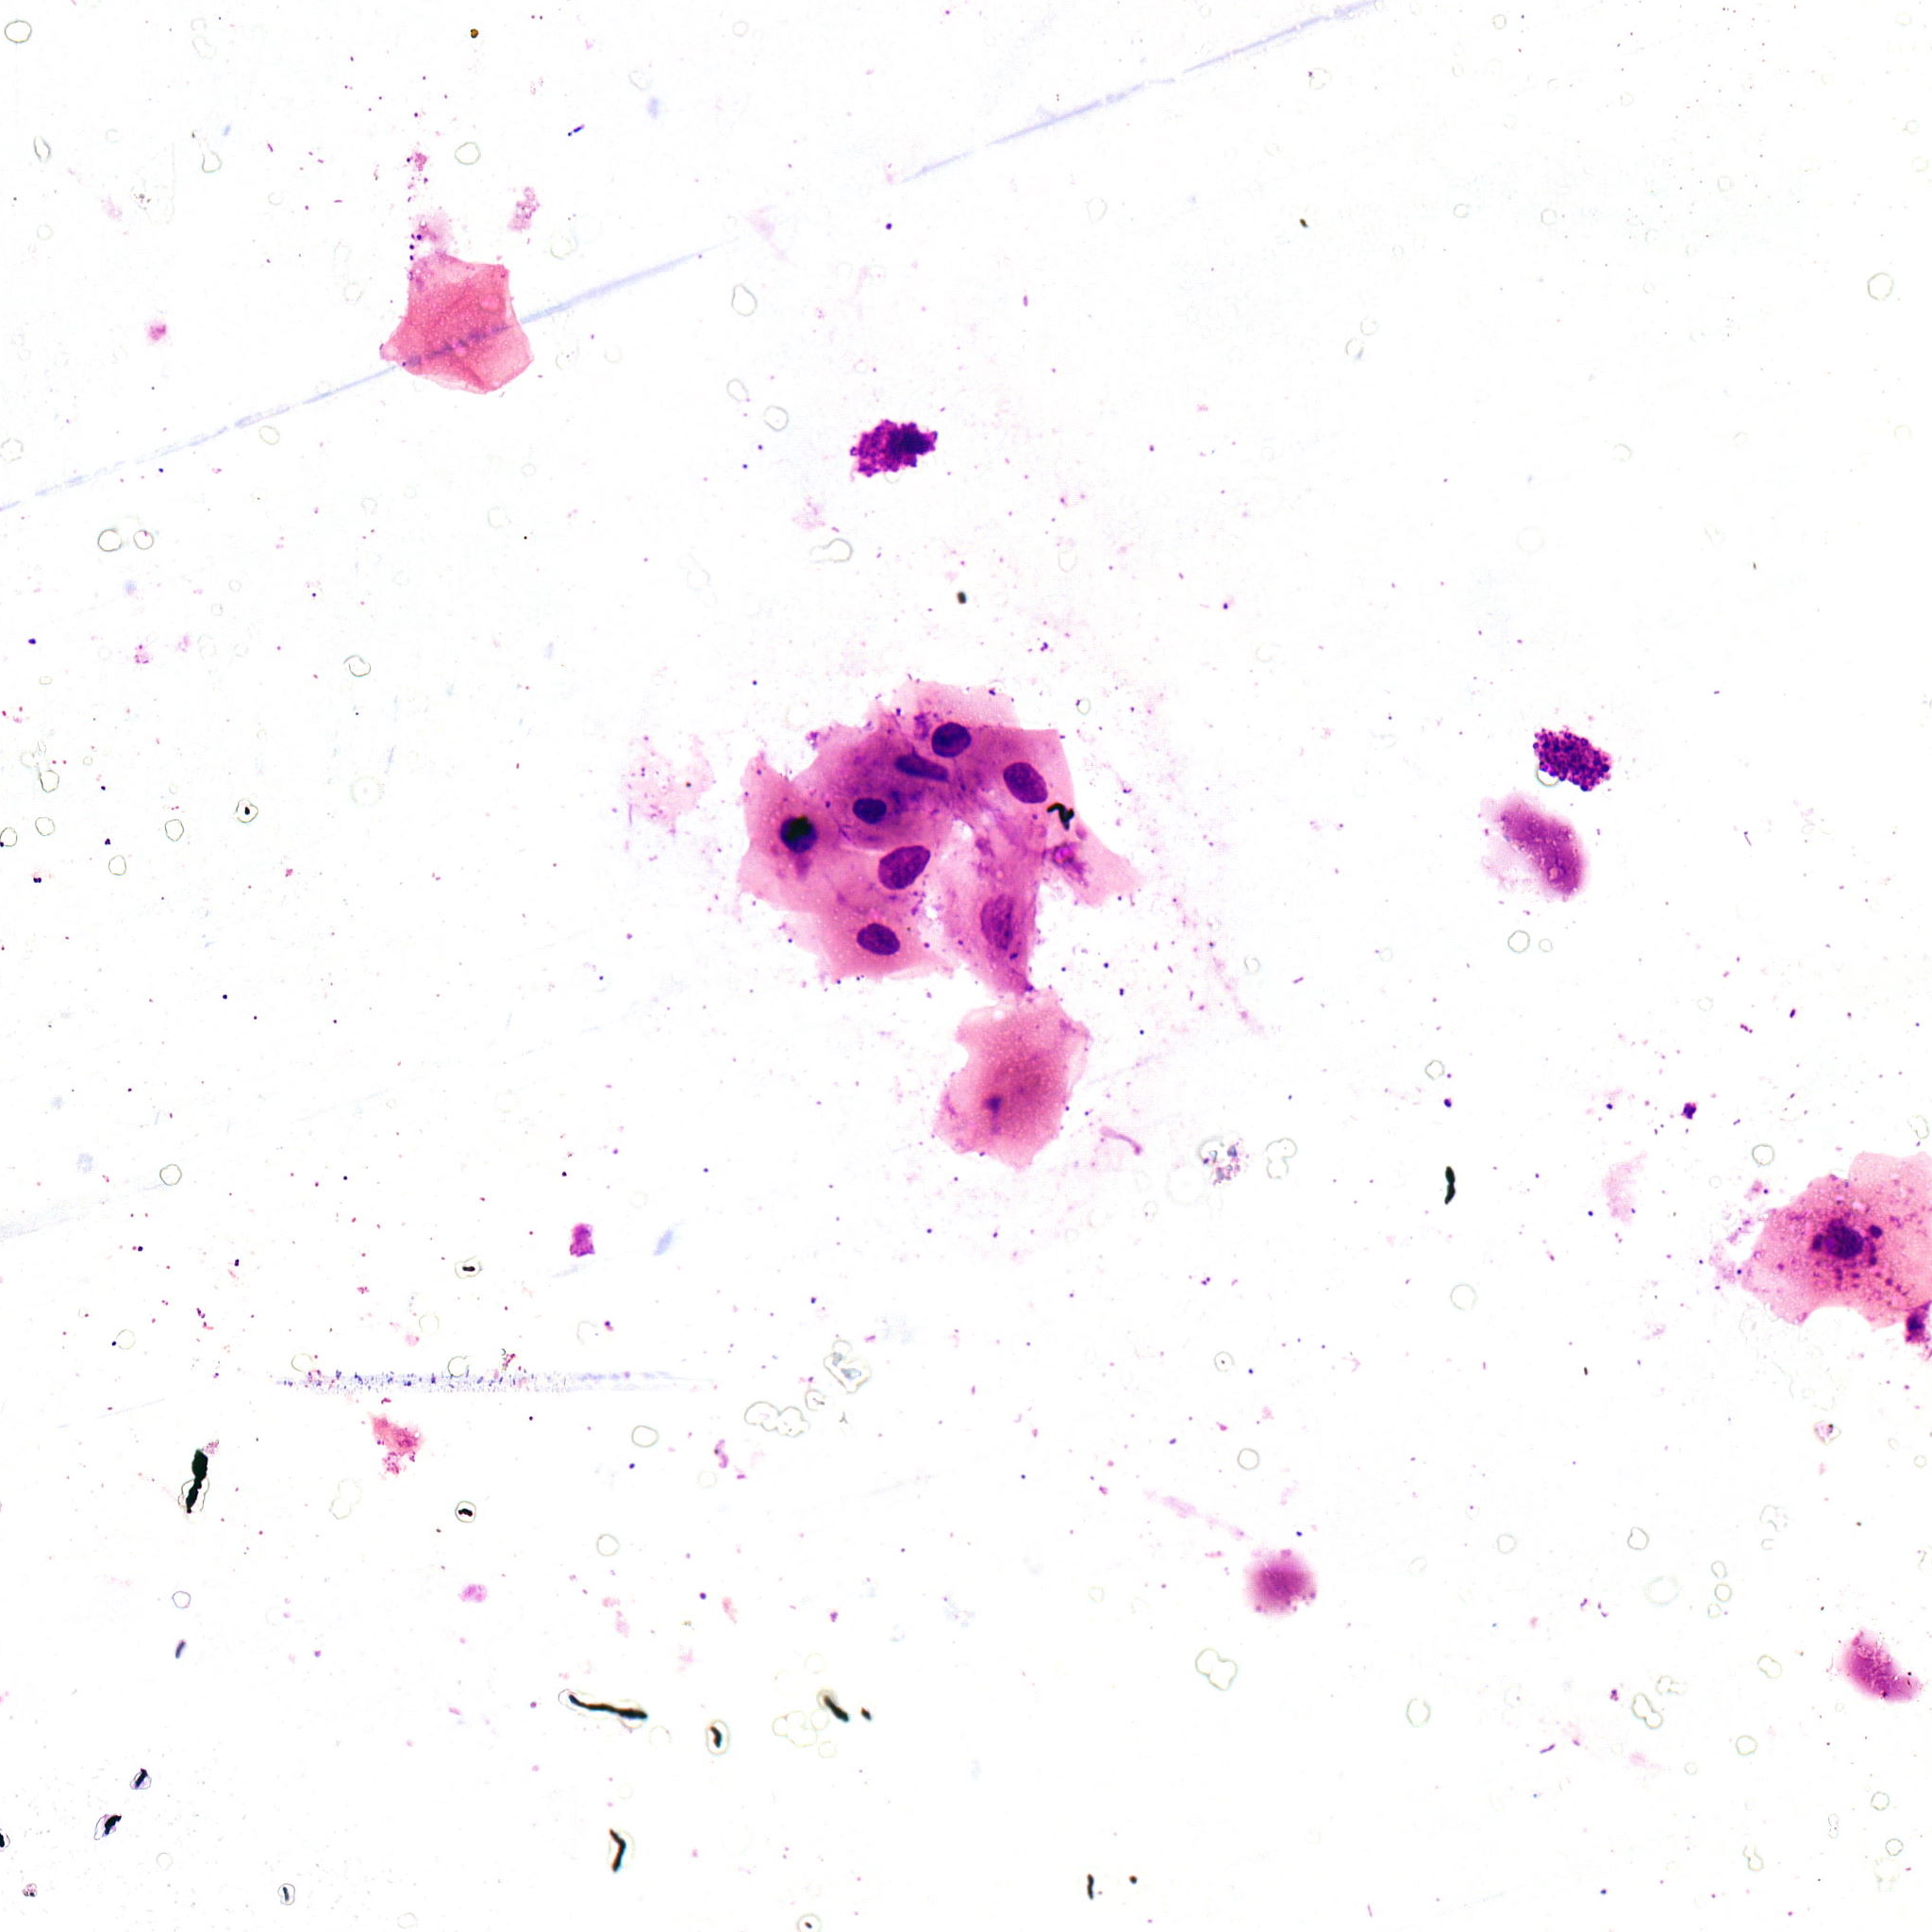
Oral brush cytology, MGG stain.
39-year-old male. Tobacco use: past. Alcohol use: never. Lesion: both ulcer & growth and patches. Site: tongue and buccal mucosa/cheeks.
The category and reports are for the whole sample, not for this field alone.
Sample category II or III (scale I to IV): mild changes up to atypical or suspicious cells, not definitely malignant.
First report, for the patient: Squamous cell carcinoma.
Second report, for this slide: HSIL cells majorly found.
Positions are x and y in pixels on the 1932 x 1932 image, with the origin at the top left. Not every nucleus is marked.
Nuclei: x=951, y=740; x=1025, y=783; x=869, y=810; x=798, y=833; x=903, y=867; x=997, y=922; x=878, y=939; x=1842, y=1238